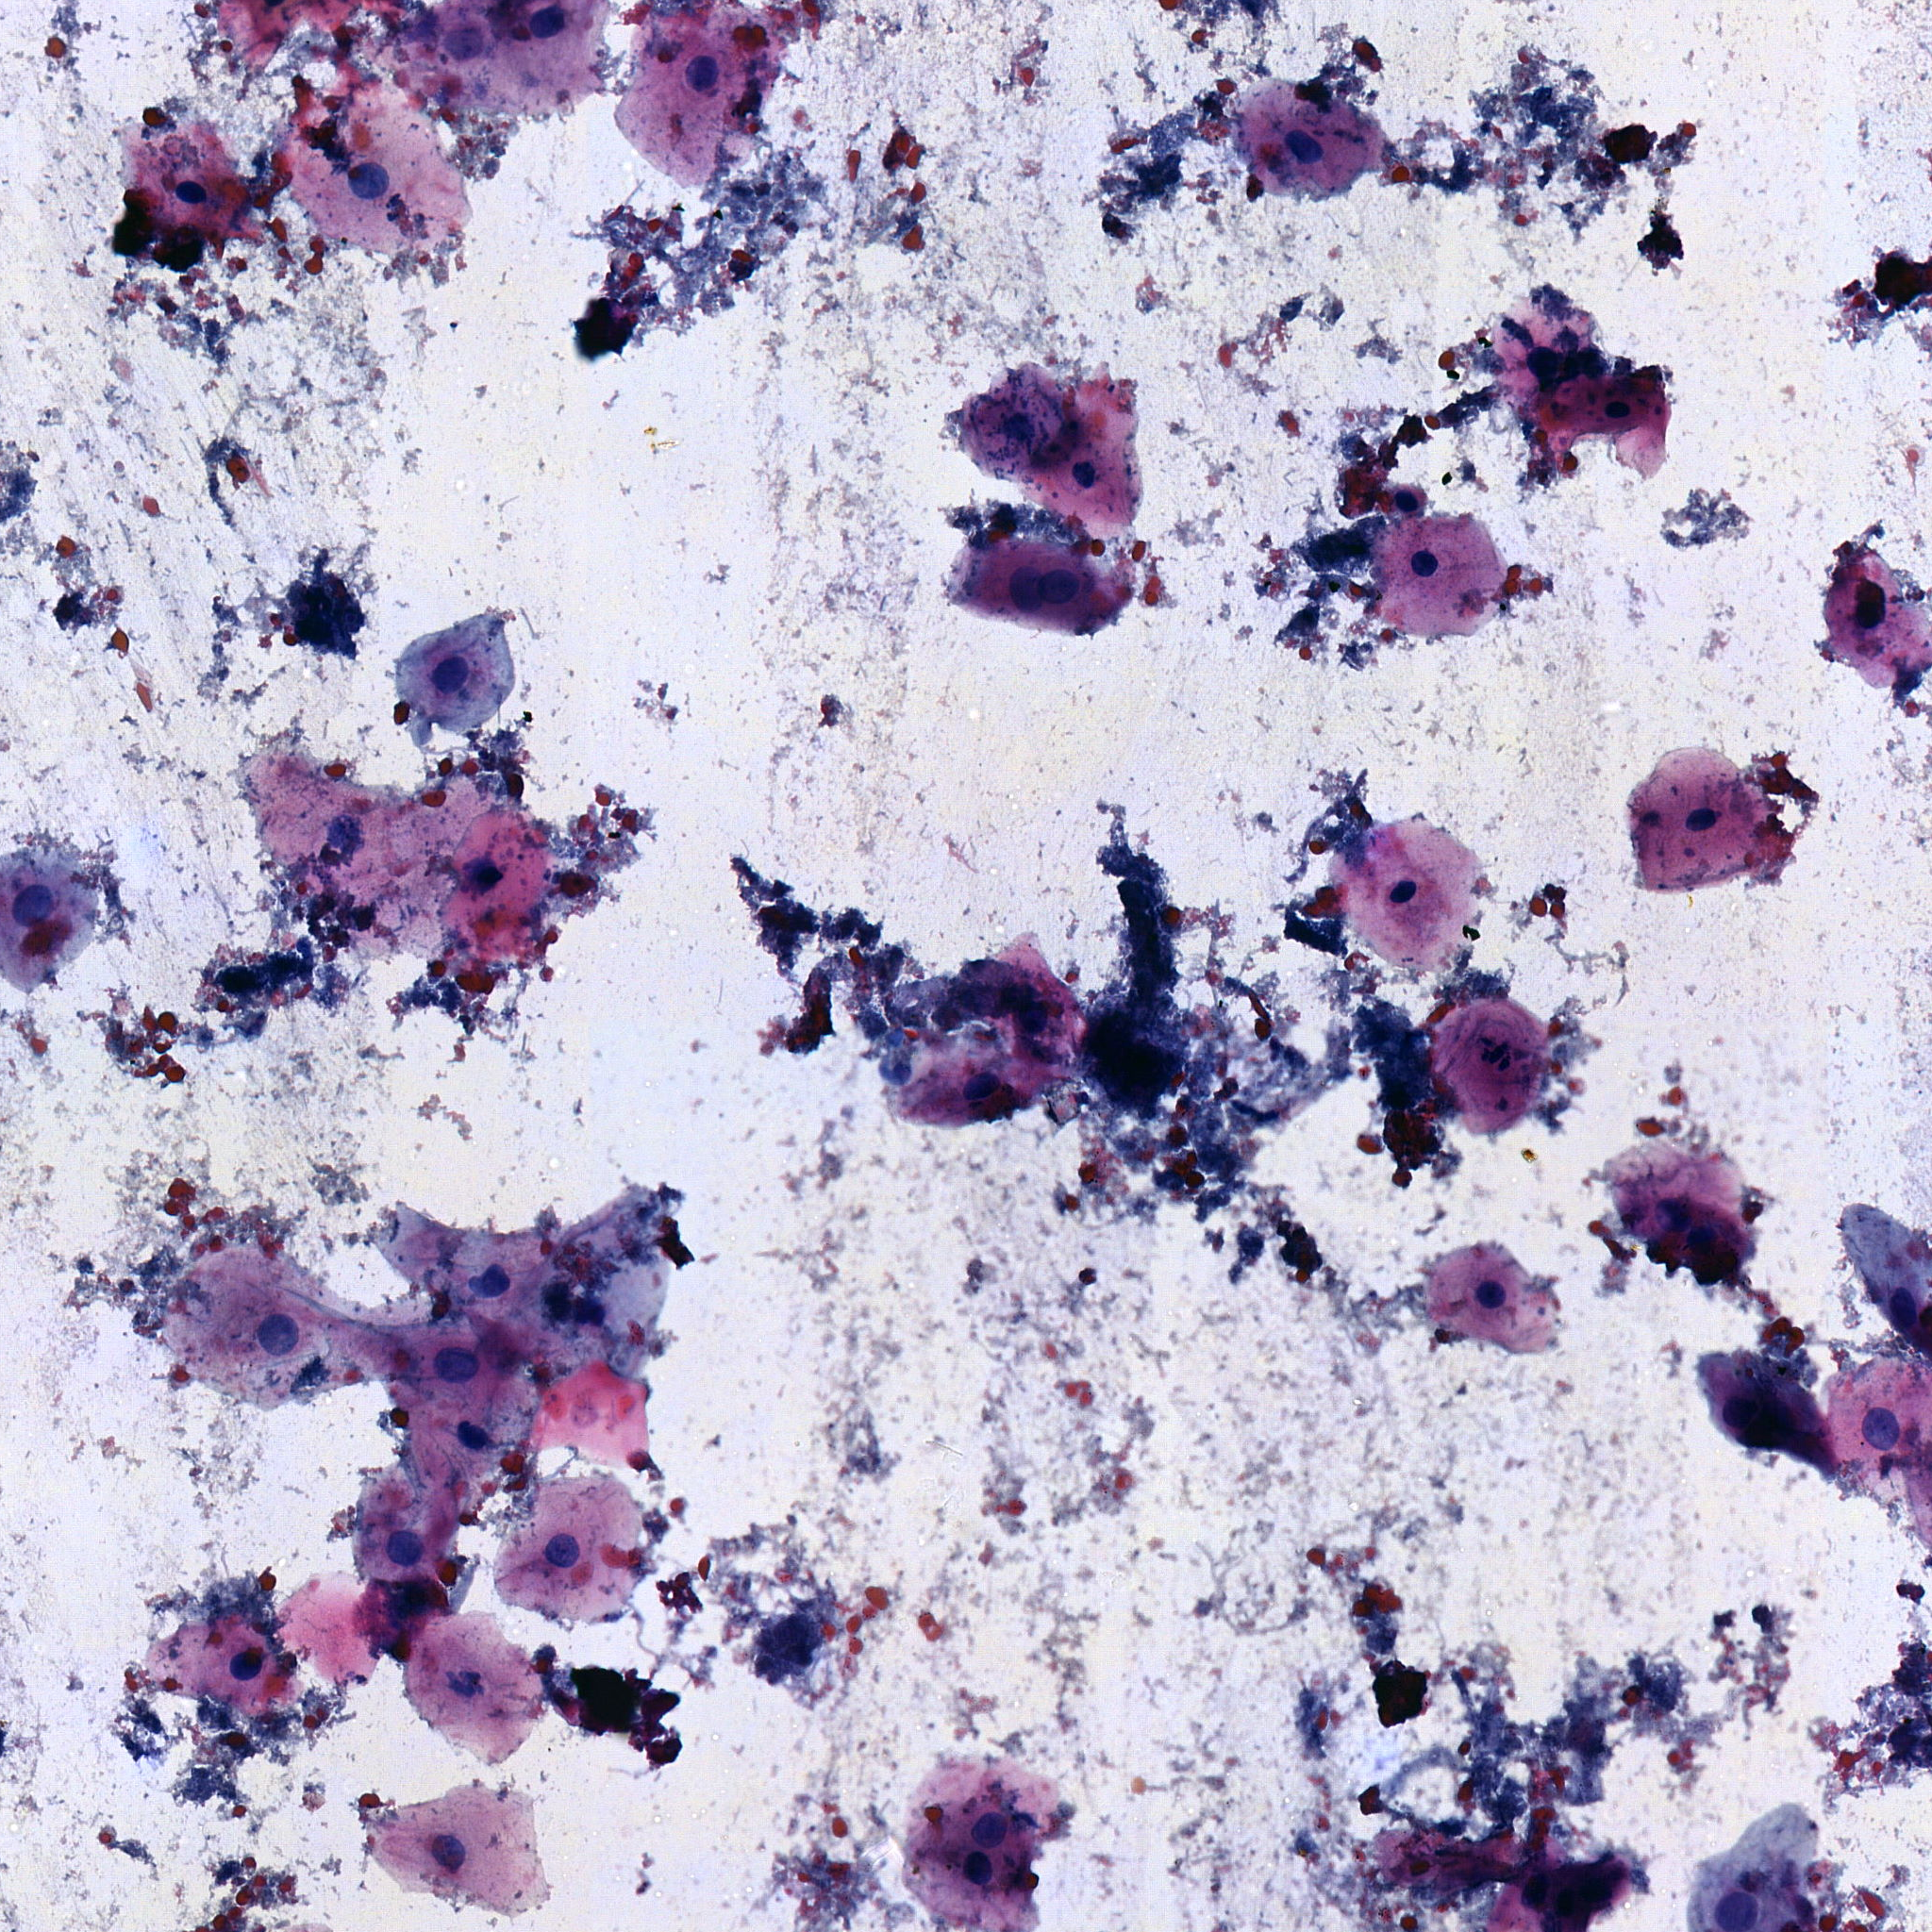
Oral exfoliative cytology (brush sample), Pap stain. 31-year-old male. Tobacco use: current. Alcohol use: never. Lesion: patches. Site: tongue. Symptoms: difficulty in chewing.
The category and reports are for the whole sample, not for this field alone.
Cytological category of the sample: I of IV, benign squamous cells without atypia.
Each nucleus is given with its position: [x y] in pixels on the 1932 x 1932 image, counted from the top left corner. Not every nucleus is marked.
Nuclei: [547 21]; [464 42]; [702 74]; [1303 147]; [367 181]; [190 192]; [1543 363]; [1617 409]; [1084 475]; [1407 500]; [1424 563]; [1059 586]; [1025 588]; [1868 616]; [450 675]; [1701 819]; [491 878]; [1403 891]; [34 906]; [1033 1018]; [1498 1053]; [983 1086]; [1671 1215]; [1701 1240]; [489 1281]; [1491 1294]; [1904 1307]; [276 1334]; [456 1365]; [1882 1429]; [474 1435]; [404 1548]; [562 1550]; [246 1666]; [991 1830]; [449 1853]; [978 1868]; [1537 1891]; [1736 1909]
Patient's initial cytology report: Normal.
Review of this slide: NILM.